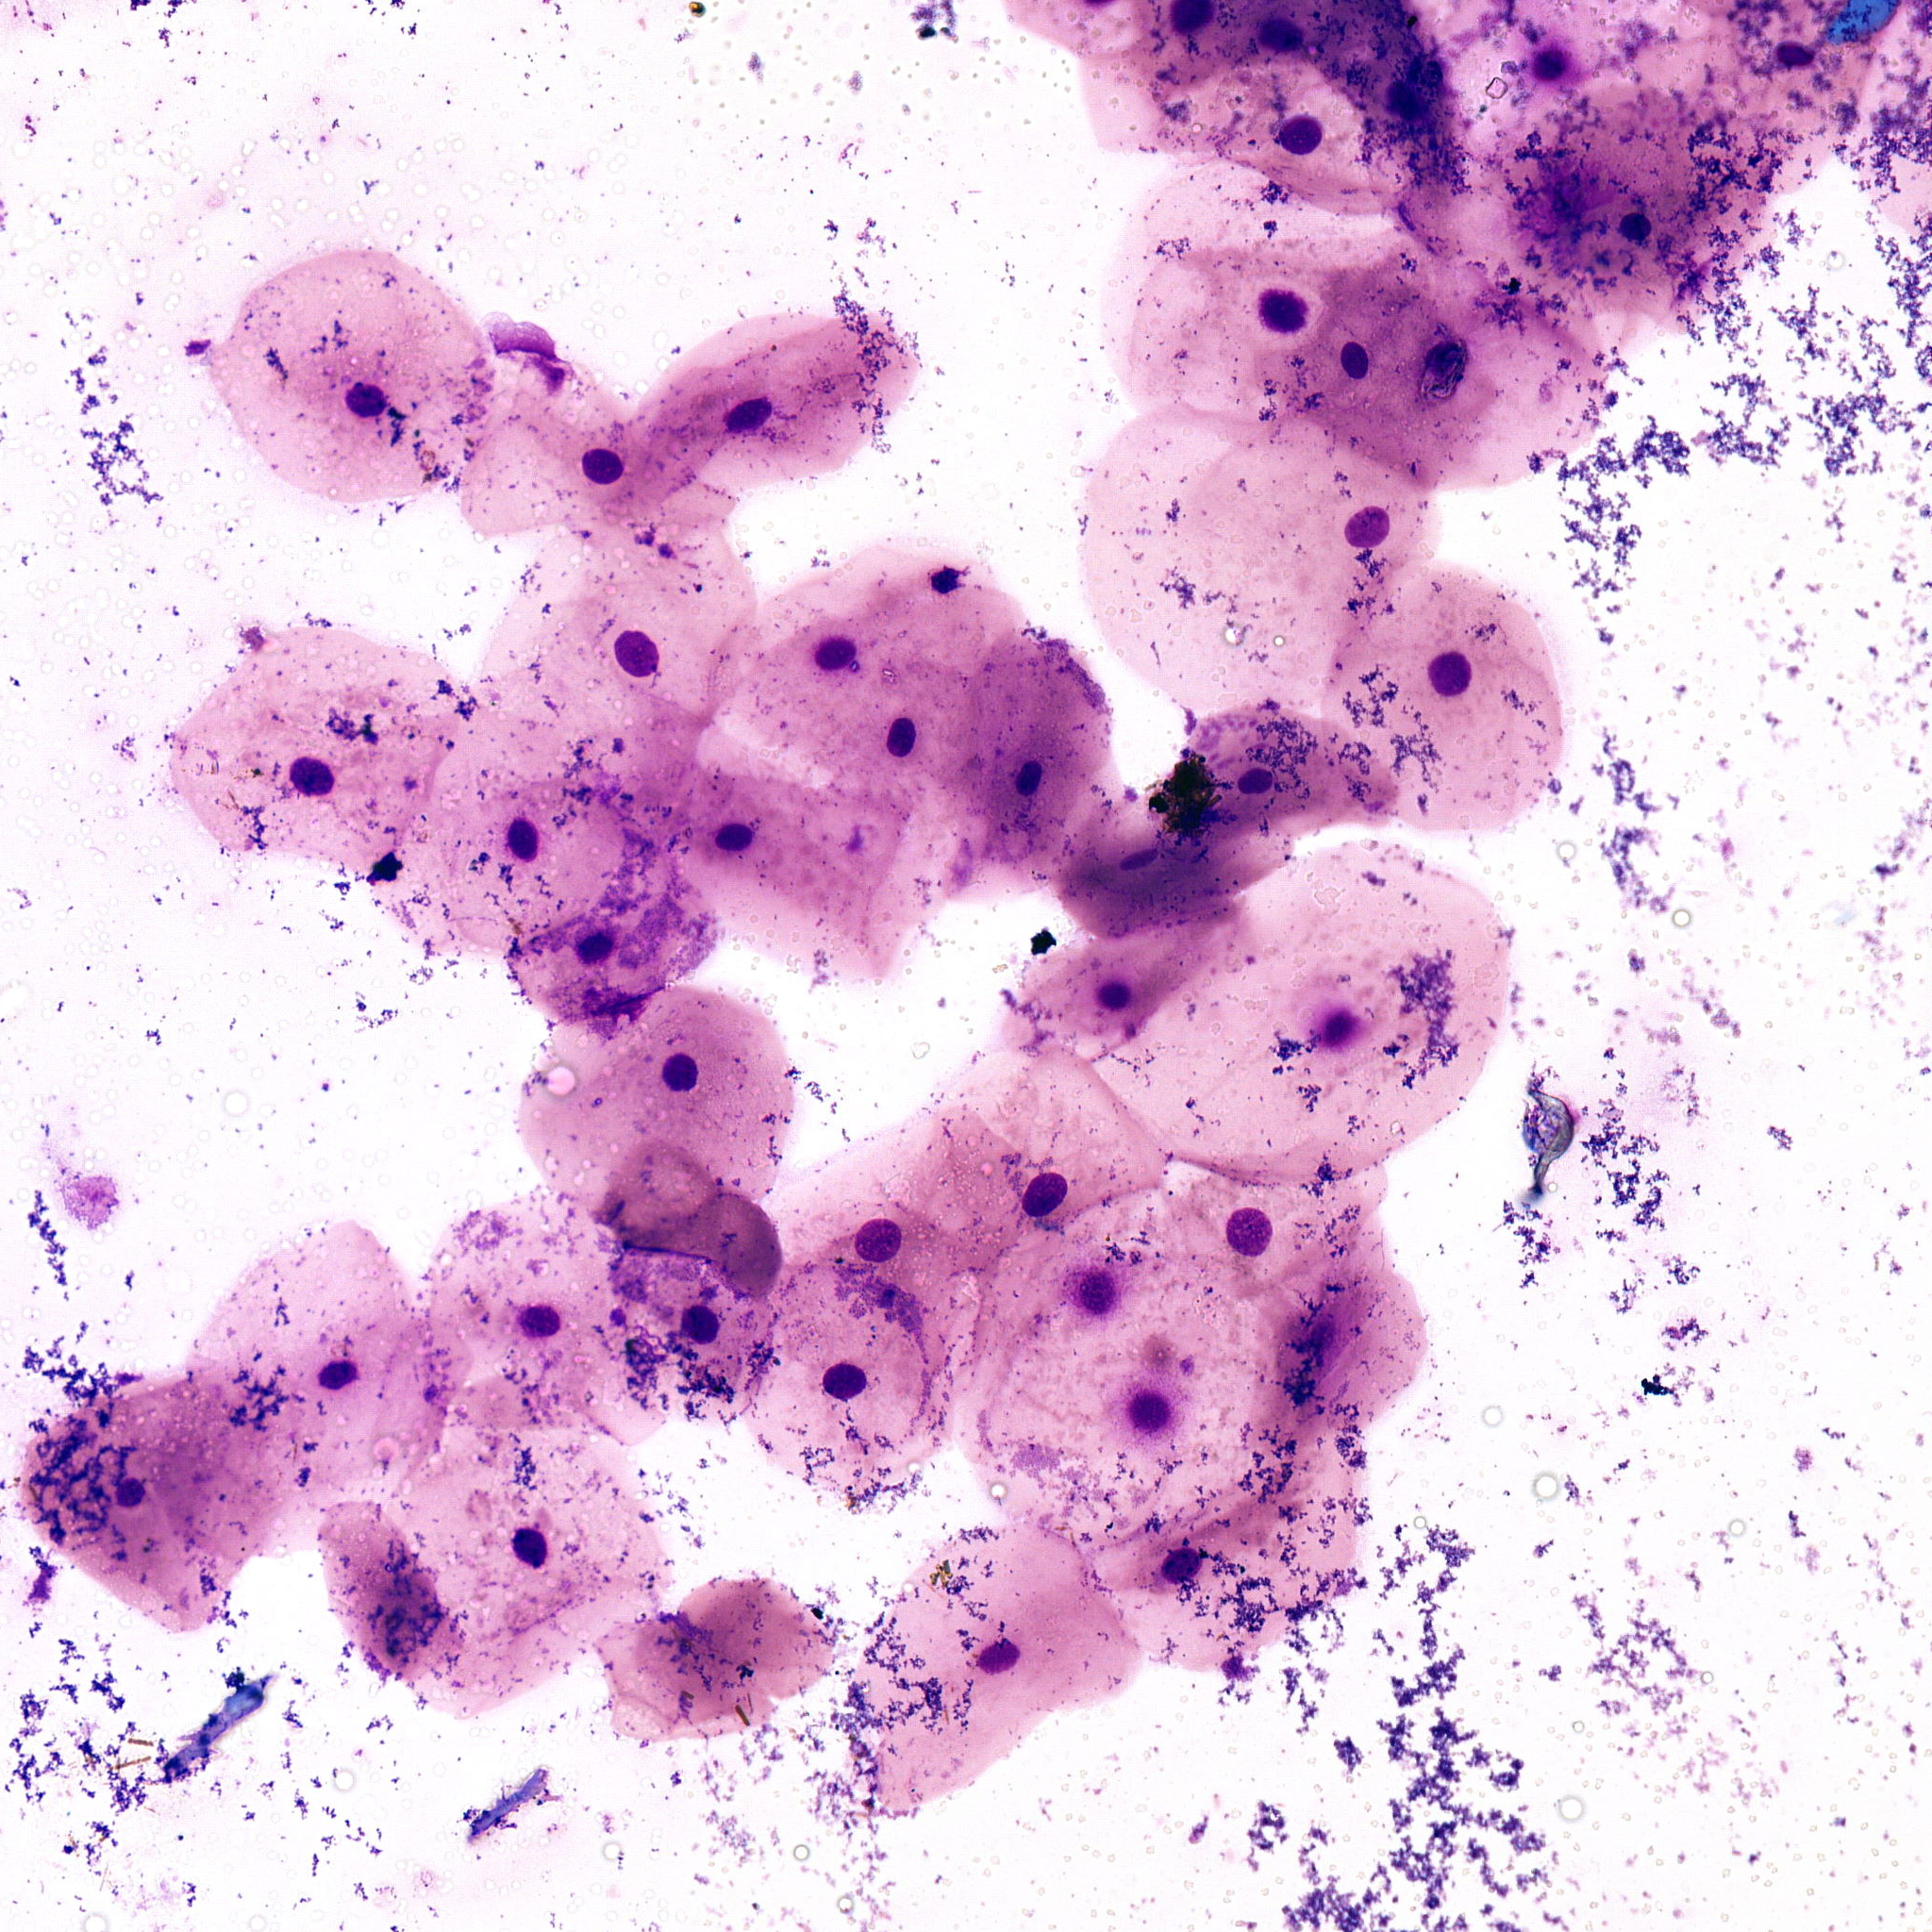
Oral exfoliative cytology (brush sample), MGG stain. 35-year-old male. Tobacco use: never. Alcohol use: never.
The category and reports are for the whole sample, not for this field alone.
Sample category I (scale I to IV): benign squamous cells without atypia.
First report, for the patient: Normal.
Second report, for this slide: NILM.
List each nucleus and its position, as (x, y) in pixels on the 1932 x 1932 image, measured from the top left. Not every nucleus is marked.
Nuclei: (1191, 18); (1281, 35); (1794, 55); (1551, 65); (1299, 135); (1635, 226); (1282, 311); (1443, 357); (1354, 360); (367, 399); (748, 415); (602, 466); (1367, 528); (945, 580); (636, 654); (835, 654); (1449, 674); (901, 737); (312, 776); (1029, 778); (1255, 780); (734, 837); (522, 839); (1139, 859); (595, 947); (1114, 995); (1340, 1030); (680, 1072); (1044, 1196); (1249, 1232); (878, 1240); (1098, 1293); (540, 1321); (700, 1324); (337, 1374); (844, 1381); (1149, 1412); (130, 1491); (529, 1548); (1182, 1566); (998, 1656)